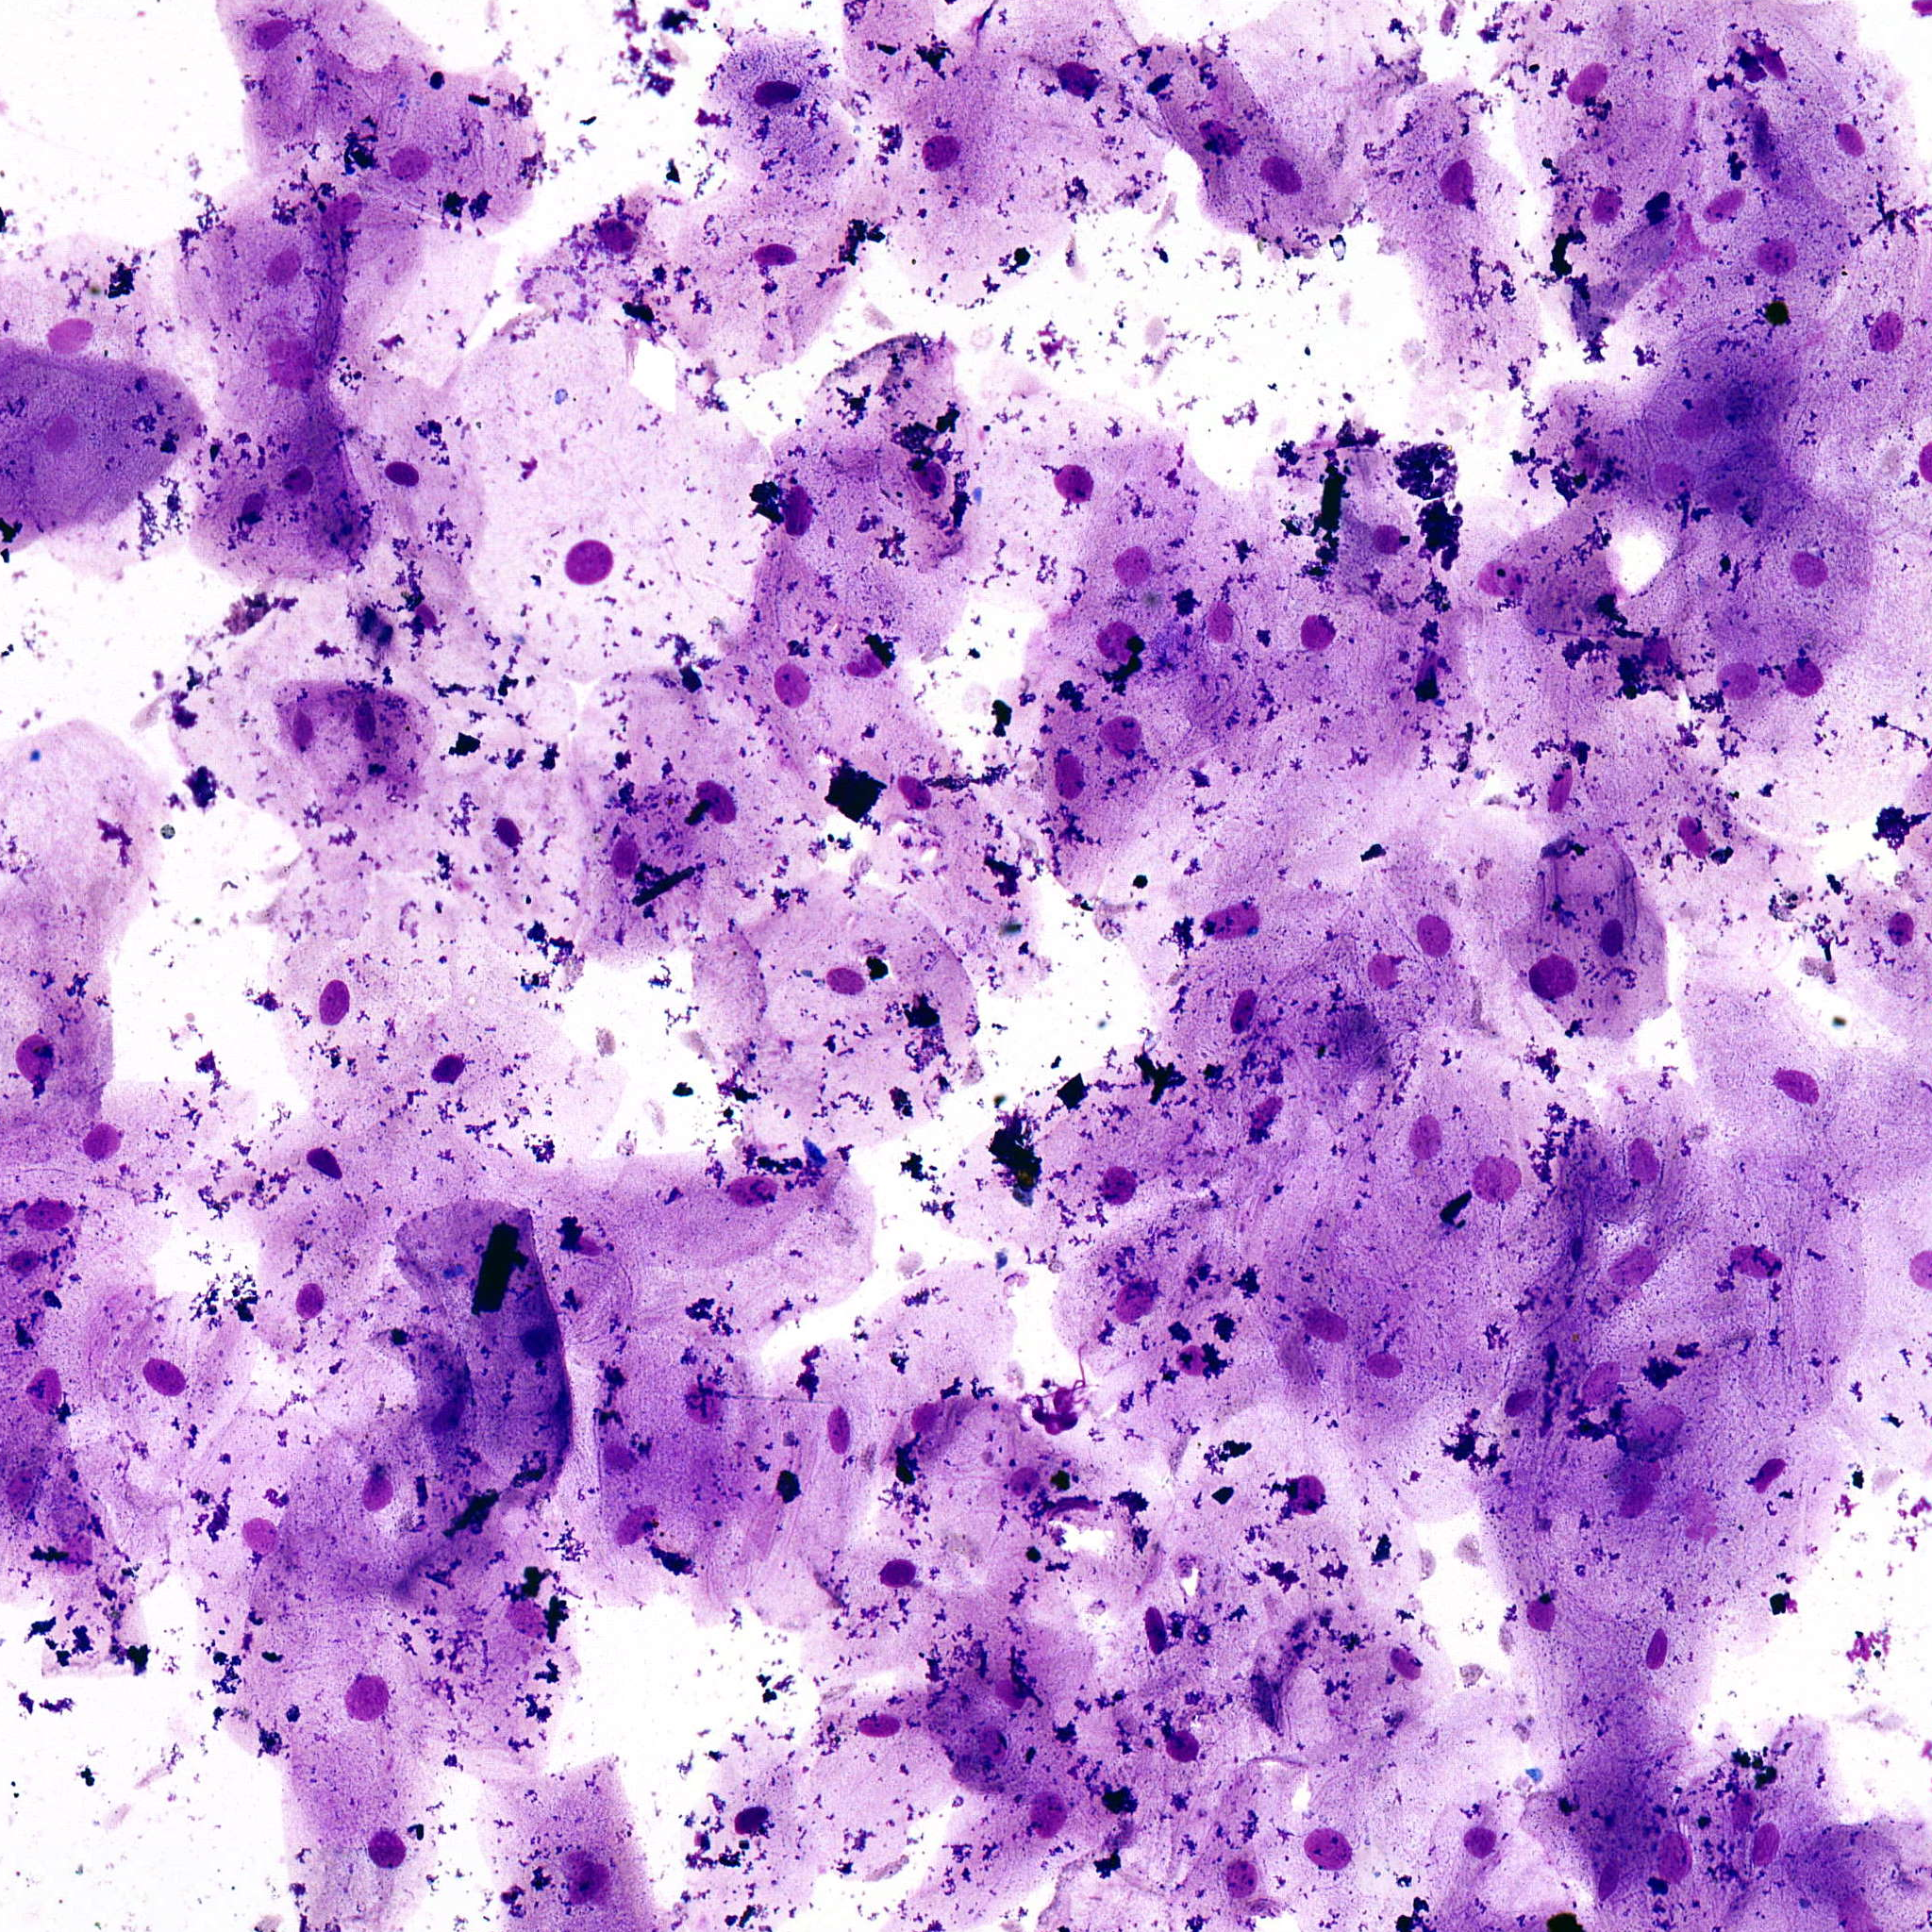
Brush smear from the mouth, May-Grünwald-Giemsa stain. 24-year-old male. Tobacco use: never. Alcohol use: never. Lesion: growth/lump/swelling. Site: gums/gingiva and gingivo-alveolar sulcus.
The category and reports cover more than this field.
Sample category I (scale I to IV): normal or benign squamous epithelial cells, no cytological atypia.
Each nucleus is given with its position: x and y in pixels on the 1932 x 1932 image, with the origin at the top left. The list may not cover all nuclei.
Nuclei: x=271, y=34; x=1771, y=61; x=1078, y=81; x=1587, y=83; x=776, y=93; x=1221, y=138; x=1849, y=140; x=941, y=153; x=410, y=163; x=1281, y=175; x=1456, y=182; x=1606, y=205; x=1724, y=206; x=341, y=210; x=615, y=235; x=774, y=255; x=1776, y=257; x=283, y=266; x=1885, y=332; x=69, y=335; x=290, y=364; x=1698, y=418; x=61, y=433; x=1585, y=455; x=1924, y=461; x=401, y=474; x=1674, y=479; x=297, y=479; x=929, y=479; x=1073, y=483; x=251, y=508; x=798, y=509; x=1386, y=539; x=588, y=562; x=1133, y=566; x=1808, y=569; x=1501, y=579; x=425, y=615; x=1219, y=621; x=1317, y=632; x=1116, y=643; x=866, y=662; x=1803, y=676; x=1737, y=680; x=791, y=685; x=365, y=719; x=302, y=729; x=1120, y=737; x=1068, y=773; x=1559, y=786; x=914, y=792; x=716, y=801; x=508, y=833; x=1694, y=837; x=624, y=856; x=1229, y=919; x=1900, y=928; x=1433, y=935; x=1612, y=938; x=1382, y=971; x=1552, y=978; x=844, y=980; x=334, y=1002; x=1243, y=1011; x=34, y=1059; x=449, y=1068; x=1795, y=1086; x=1266, y=1113; x=1425, y=1137; x=102, y=1142; x=1643, y=1161; x=324, y=1163; x=1496, y=1179; x=1116, y=1185; x=752, y=1190; x=48, y=1214; x=588, y=1243; x=1756, y=1261; x=23, y=1262; x=1632, y=1265; x=1920, y=1270; x=1136, y=1300; x=310, y=1301; x=1324, y=1324; x=1192, y=1360; x=1383, y=1364; x=163, y=1376; x=1600, y=1383; x=43, y=1390; x=700, y=1398; x=1520, y=1402; x=1650, y=1423; x=838, y=1429; x=620, y=1457; x=1769, y=1475; x=1024, y=1481; x=376, y=1487; x=1641, y=1490; x=1306, y=1494; x=636, y=1524; x=259, y=1536; x=75, y=1554; x=897, y=1573; x=1541, y=1615; x=525, y=1618; x=1155, y=1630; x=1656, y=1648; x=1405, y=1662; x=366, y=1697; x=878, y=1724; x=1182, y=1746; x=1742, y=1810; x=1048, y=1814; x=1481, y=1842; x=1765, y=1843; x=386, y=1849; x=1327, y=1849; x=1674, y=1857; x=586, y=1876; x=1241, y=1878; x=1608, y=1879; x=1859, y=1912
Original report on the patient: Normal.
Later read of this slide: NILM.